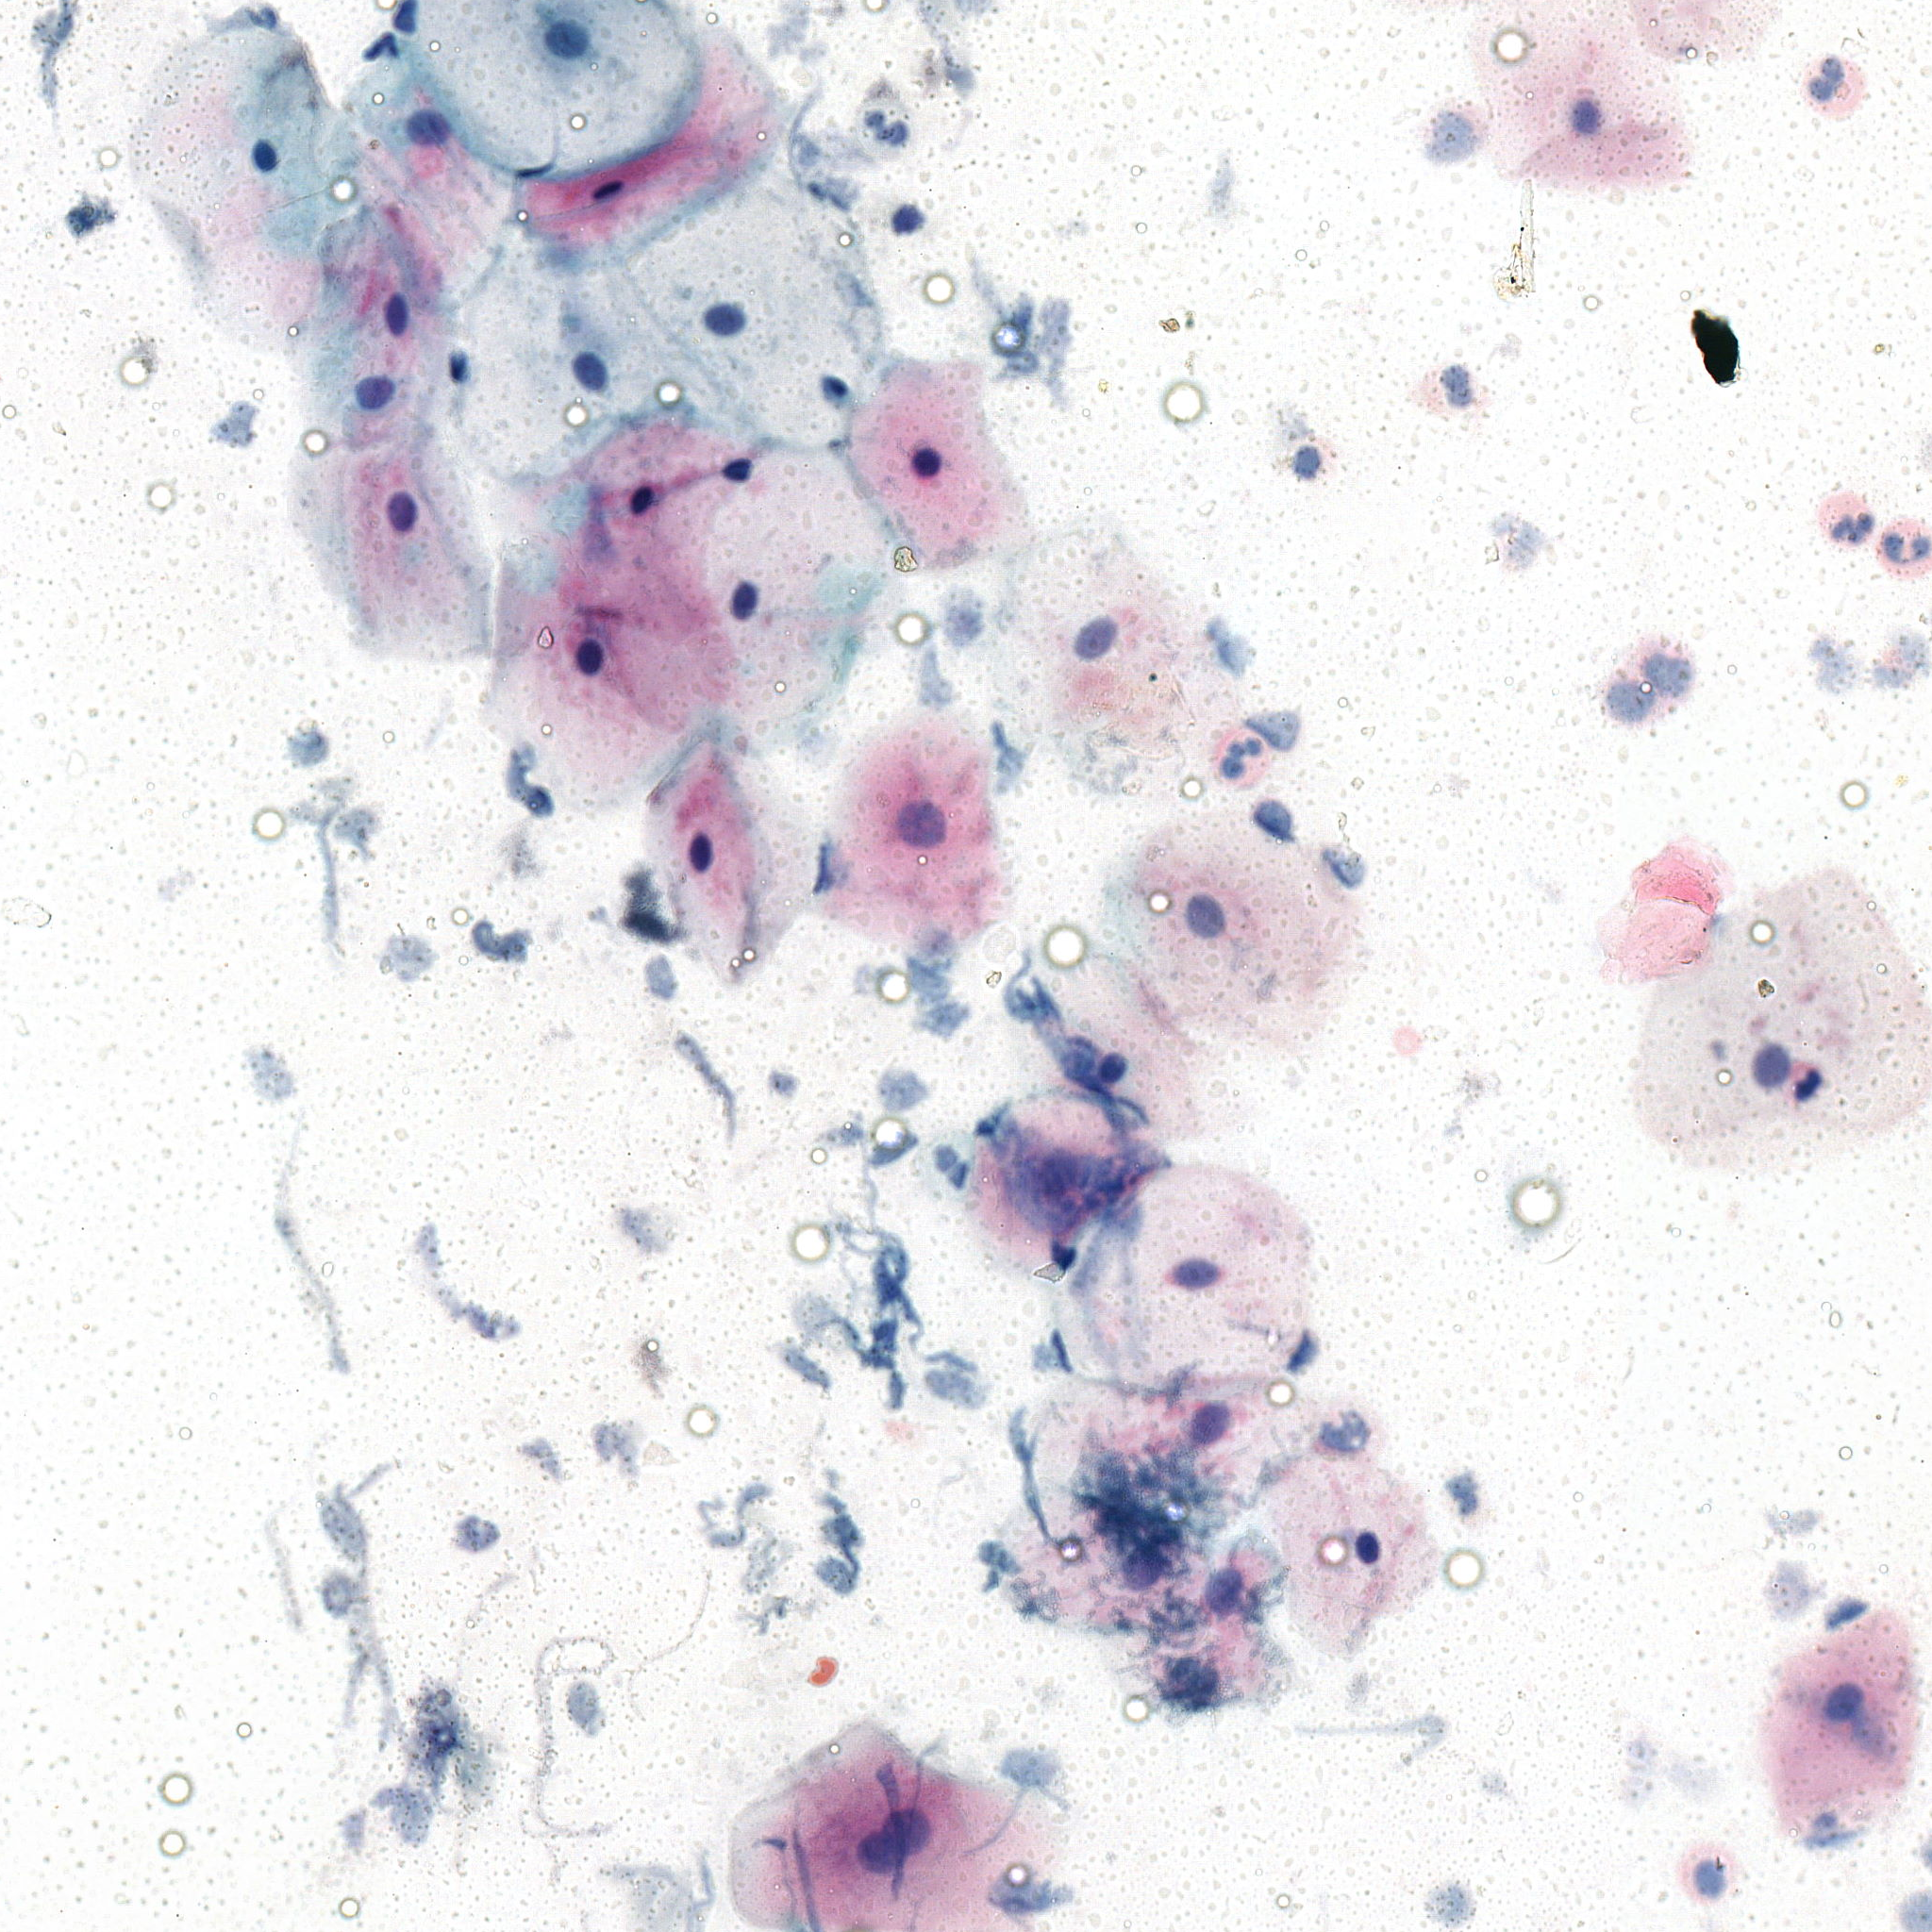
Cells brushed from the oral mucosa, Pap stain.
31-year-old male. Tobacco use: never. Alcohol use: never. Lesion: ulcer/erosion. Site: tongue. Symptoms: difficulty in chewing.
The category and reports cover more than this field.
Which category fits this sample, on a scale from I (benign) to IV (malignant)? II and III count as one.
Category II or III: changes from mild to suspicious, short of a definite malignant diagnosis.
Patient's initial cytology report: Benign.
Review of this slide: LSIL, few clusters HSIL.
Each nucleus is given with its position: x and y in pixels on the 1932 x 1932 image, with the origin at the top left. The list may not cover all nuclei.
Nuclei: x=566, y=39; x=1586, y=116; x=428, y=127; x=265, y=155; x=396, y=314; x=724, y=319; x=590, y=371; x=834, y=388; x=375, y=392; x=926, y=462; x=737, y=469; x=642, y=500; x=401, y=511; x=744, y=600; x=1096, y=637; x=590, y=656; x=920, y=824; x=700, y=852; x=1205, y=916; x=1772, y=1066; x=1112, y=1068; x=1195, y=1274; x=1210, y=1423; x=1367, y=1547; x=1224, y=1591; x=1844, y=1705; x=907, y=1832